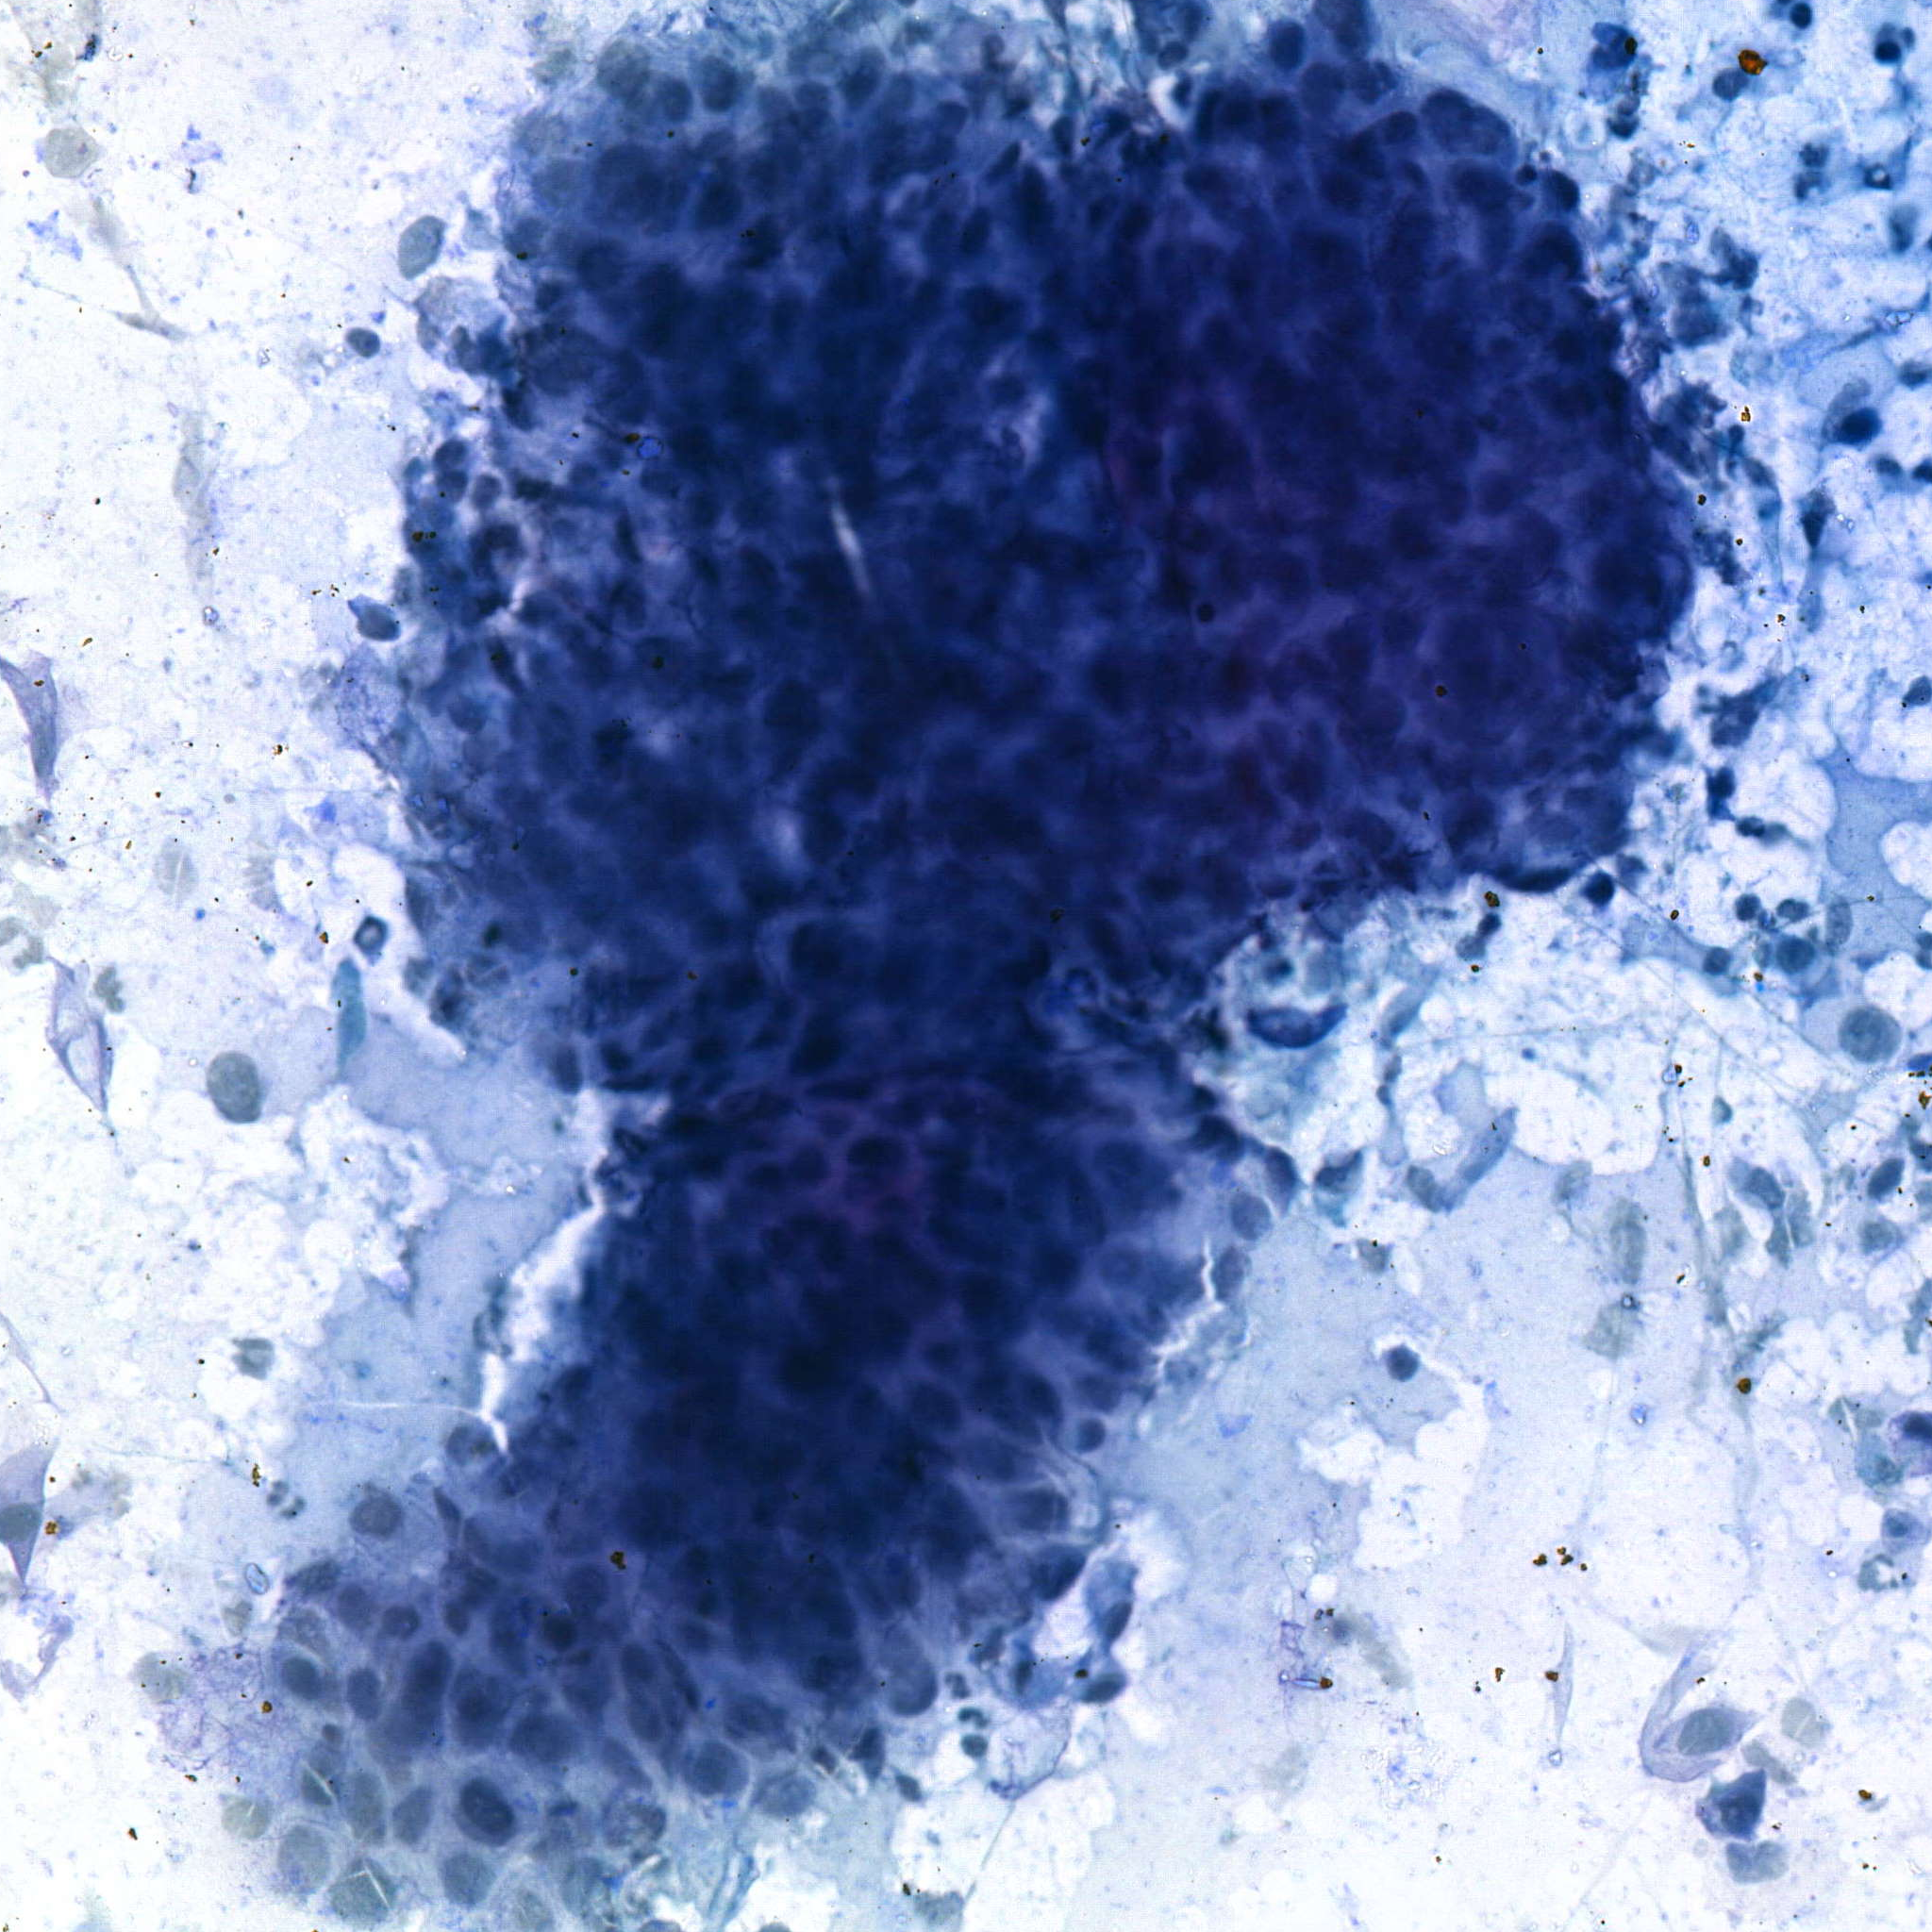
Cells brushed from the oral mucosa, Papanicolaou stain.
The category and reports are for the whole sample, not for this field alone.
The sample was graded category IV on a scale from I to IV: malignant cells with marked atypia.
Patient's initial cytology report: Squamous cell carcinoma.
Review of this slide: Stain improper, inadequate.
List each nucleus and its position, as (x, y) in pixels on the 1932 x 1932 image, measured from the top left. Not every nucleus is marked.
Nuclei: (374, 1513); (354, 1608); (400, 1622); (300, 1676); (428, 1685); (364, 1693); (480, 1708); (544, 1735); (364, 1805); (487, 1807); (411, 1819); (467, 1880)